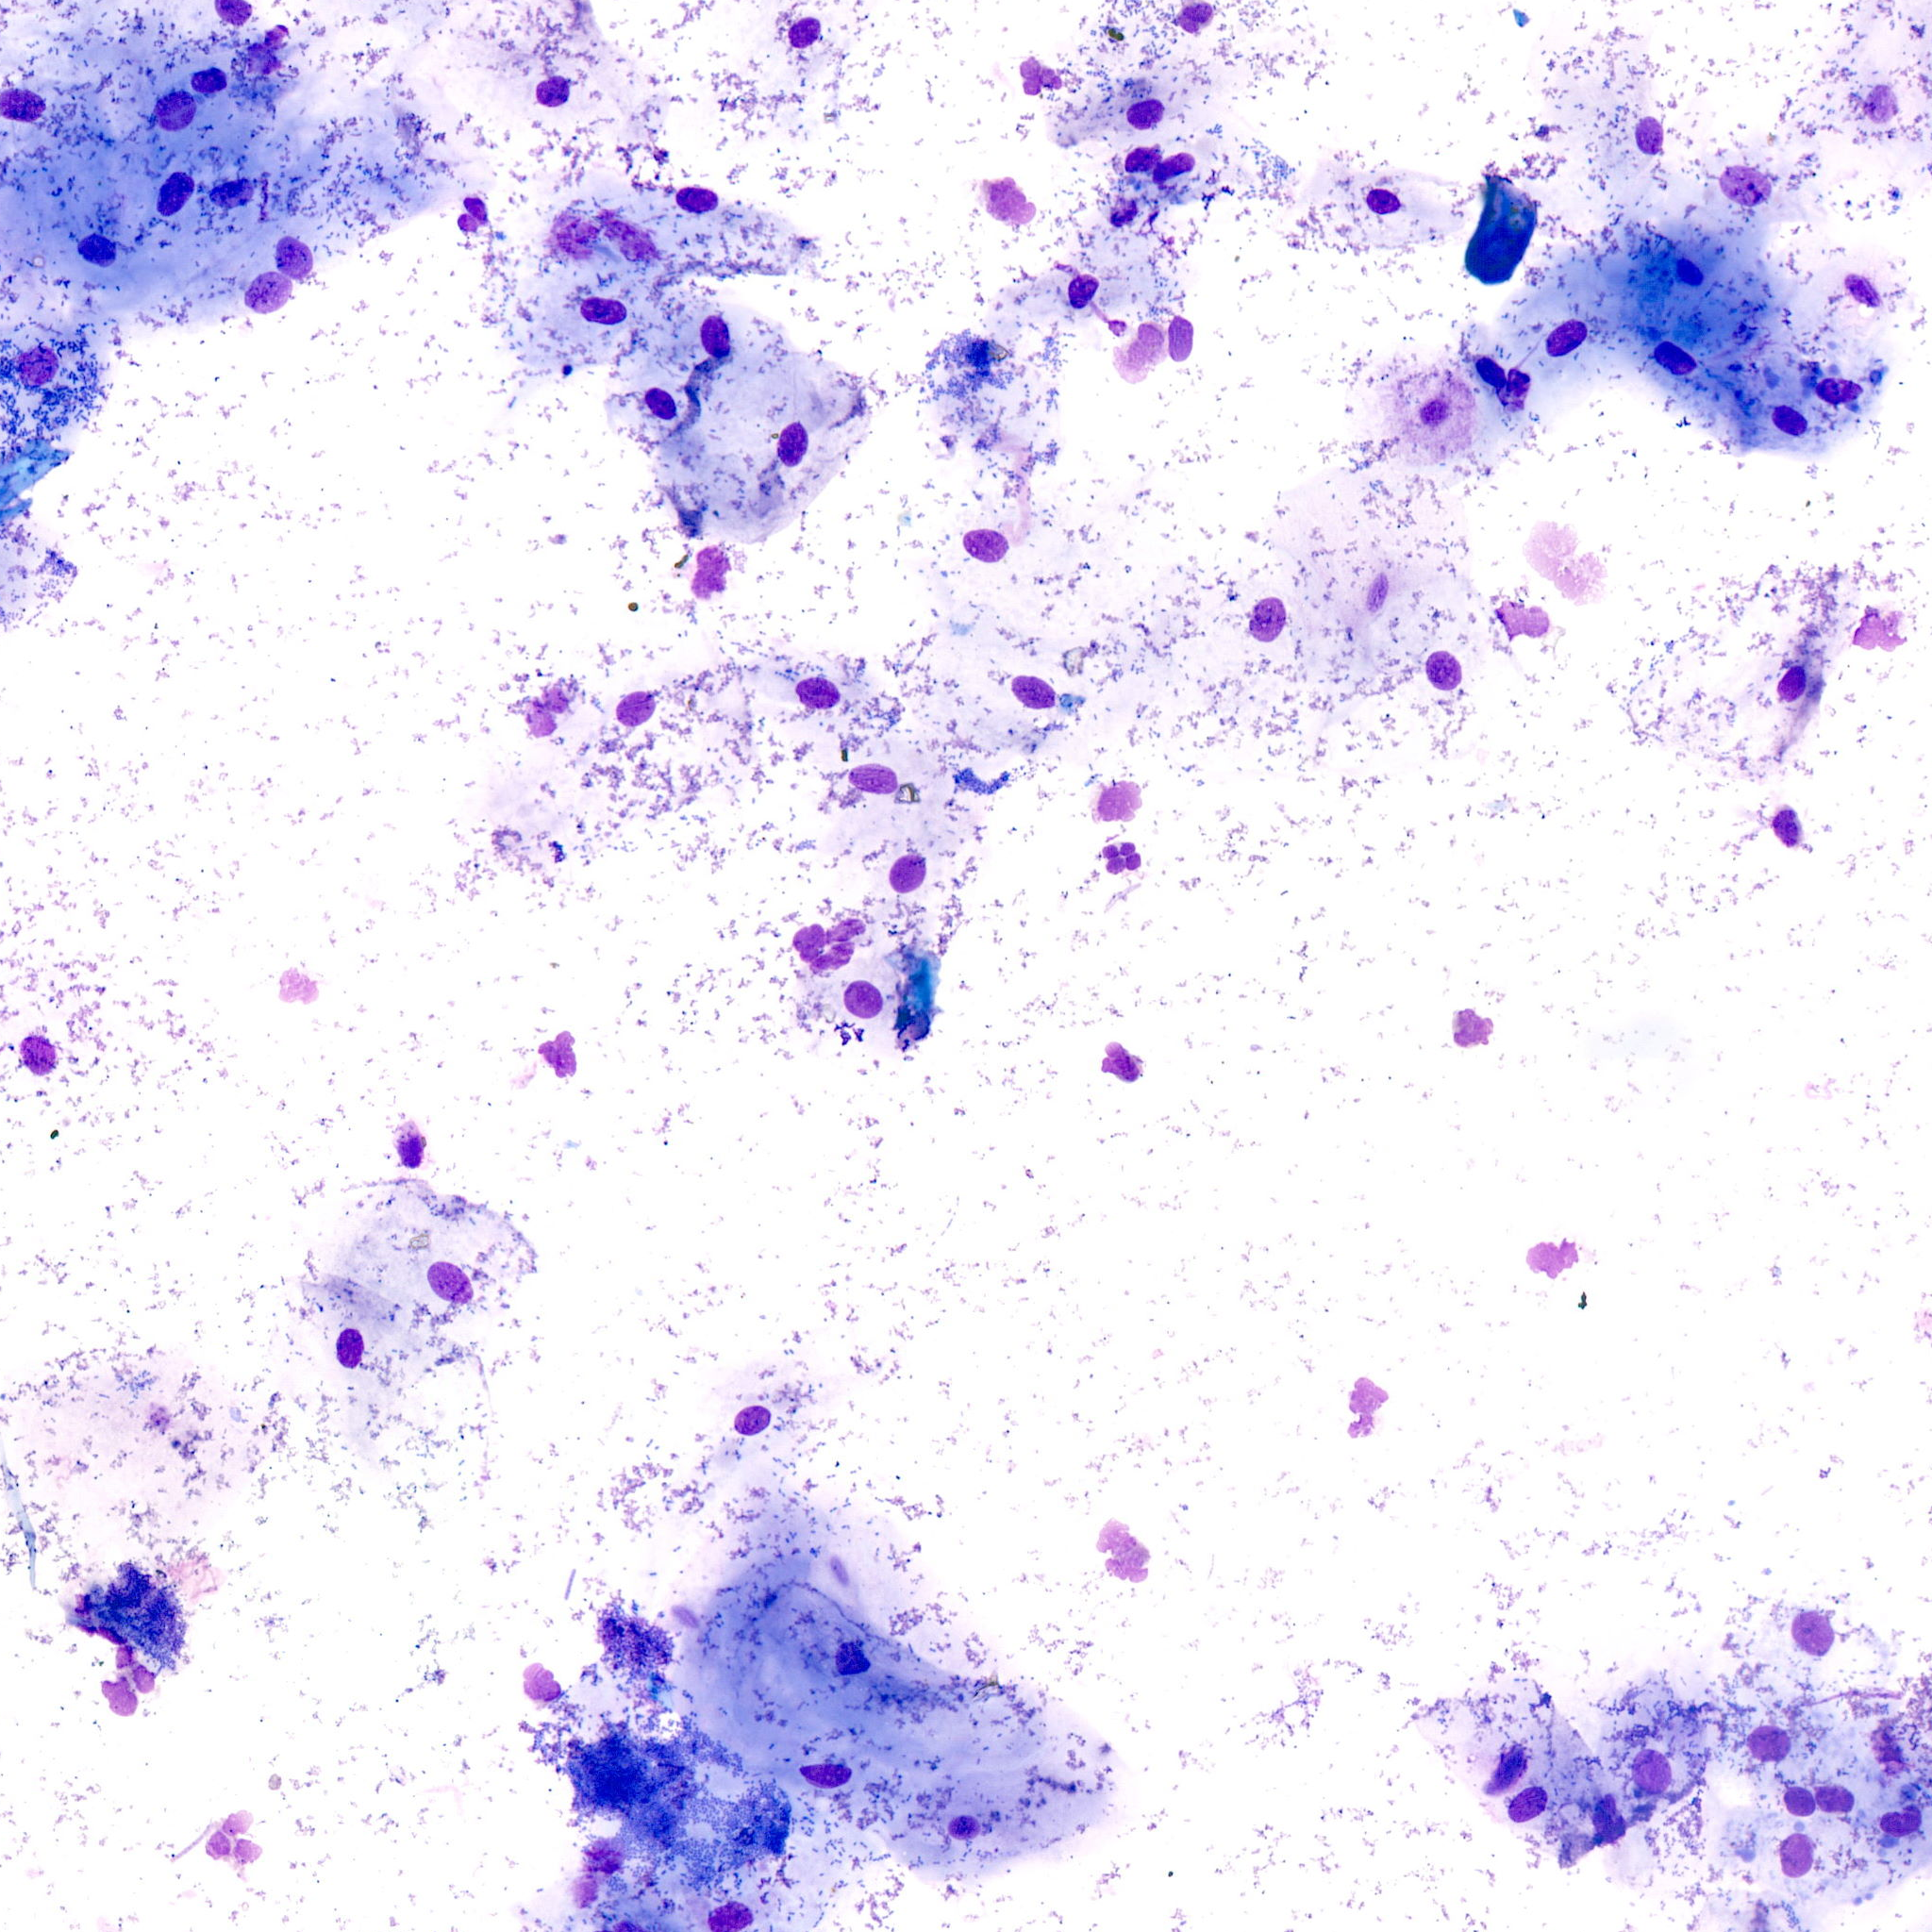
Oral exfoliative cytology (brush sample), Pap stain.
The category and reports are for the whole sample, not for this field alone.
The sample was graded category II or III on a scale from I to IV: mild changes up to atypical or suspicious cells, not definitely malignant.
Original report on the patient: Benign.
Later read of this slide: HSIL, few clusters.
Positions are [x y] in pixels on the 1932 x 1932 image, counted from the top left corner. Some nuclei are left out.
Nuclei: [233 13]; [804 33]; [208 81]; [553 92]; [23 105]; [1881 105]; [175 110]; [1145 114]; [1649 135]; [1143 160]; [1174 169]; [1746 186]; [232 193]; [175 194]; [697 200]; [1383 200]; [97 250]; [295 258]; [1690 272]; [1862 290]; [1083 291]; [268 293]; [603 310]; [715 336]; [1566 337]; [1181 339]; [1675 358]; [37 365]; [1491 374]; [1838 391]; [659 403]; [1434 411]; [1790 420]; [792 443]; [986 546]; [1378 591]; [1267 619]; [1443 670]; [1792 683]; [1034 692]; [817 693]; [637 708]; [874 779]; [907 874]; [863 999]; [38 1055]; [450 1283]; [350 1348]; [1813 1633]; [852 1659]; [1768 1743]; [1652 1772]; [825 1774]; [1834 1799]; [1799 1801]; [1527 1804]; [1900 1821]; [964 1827]; [1796 1854]; [730 1916]